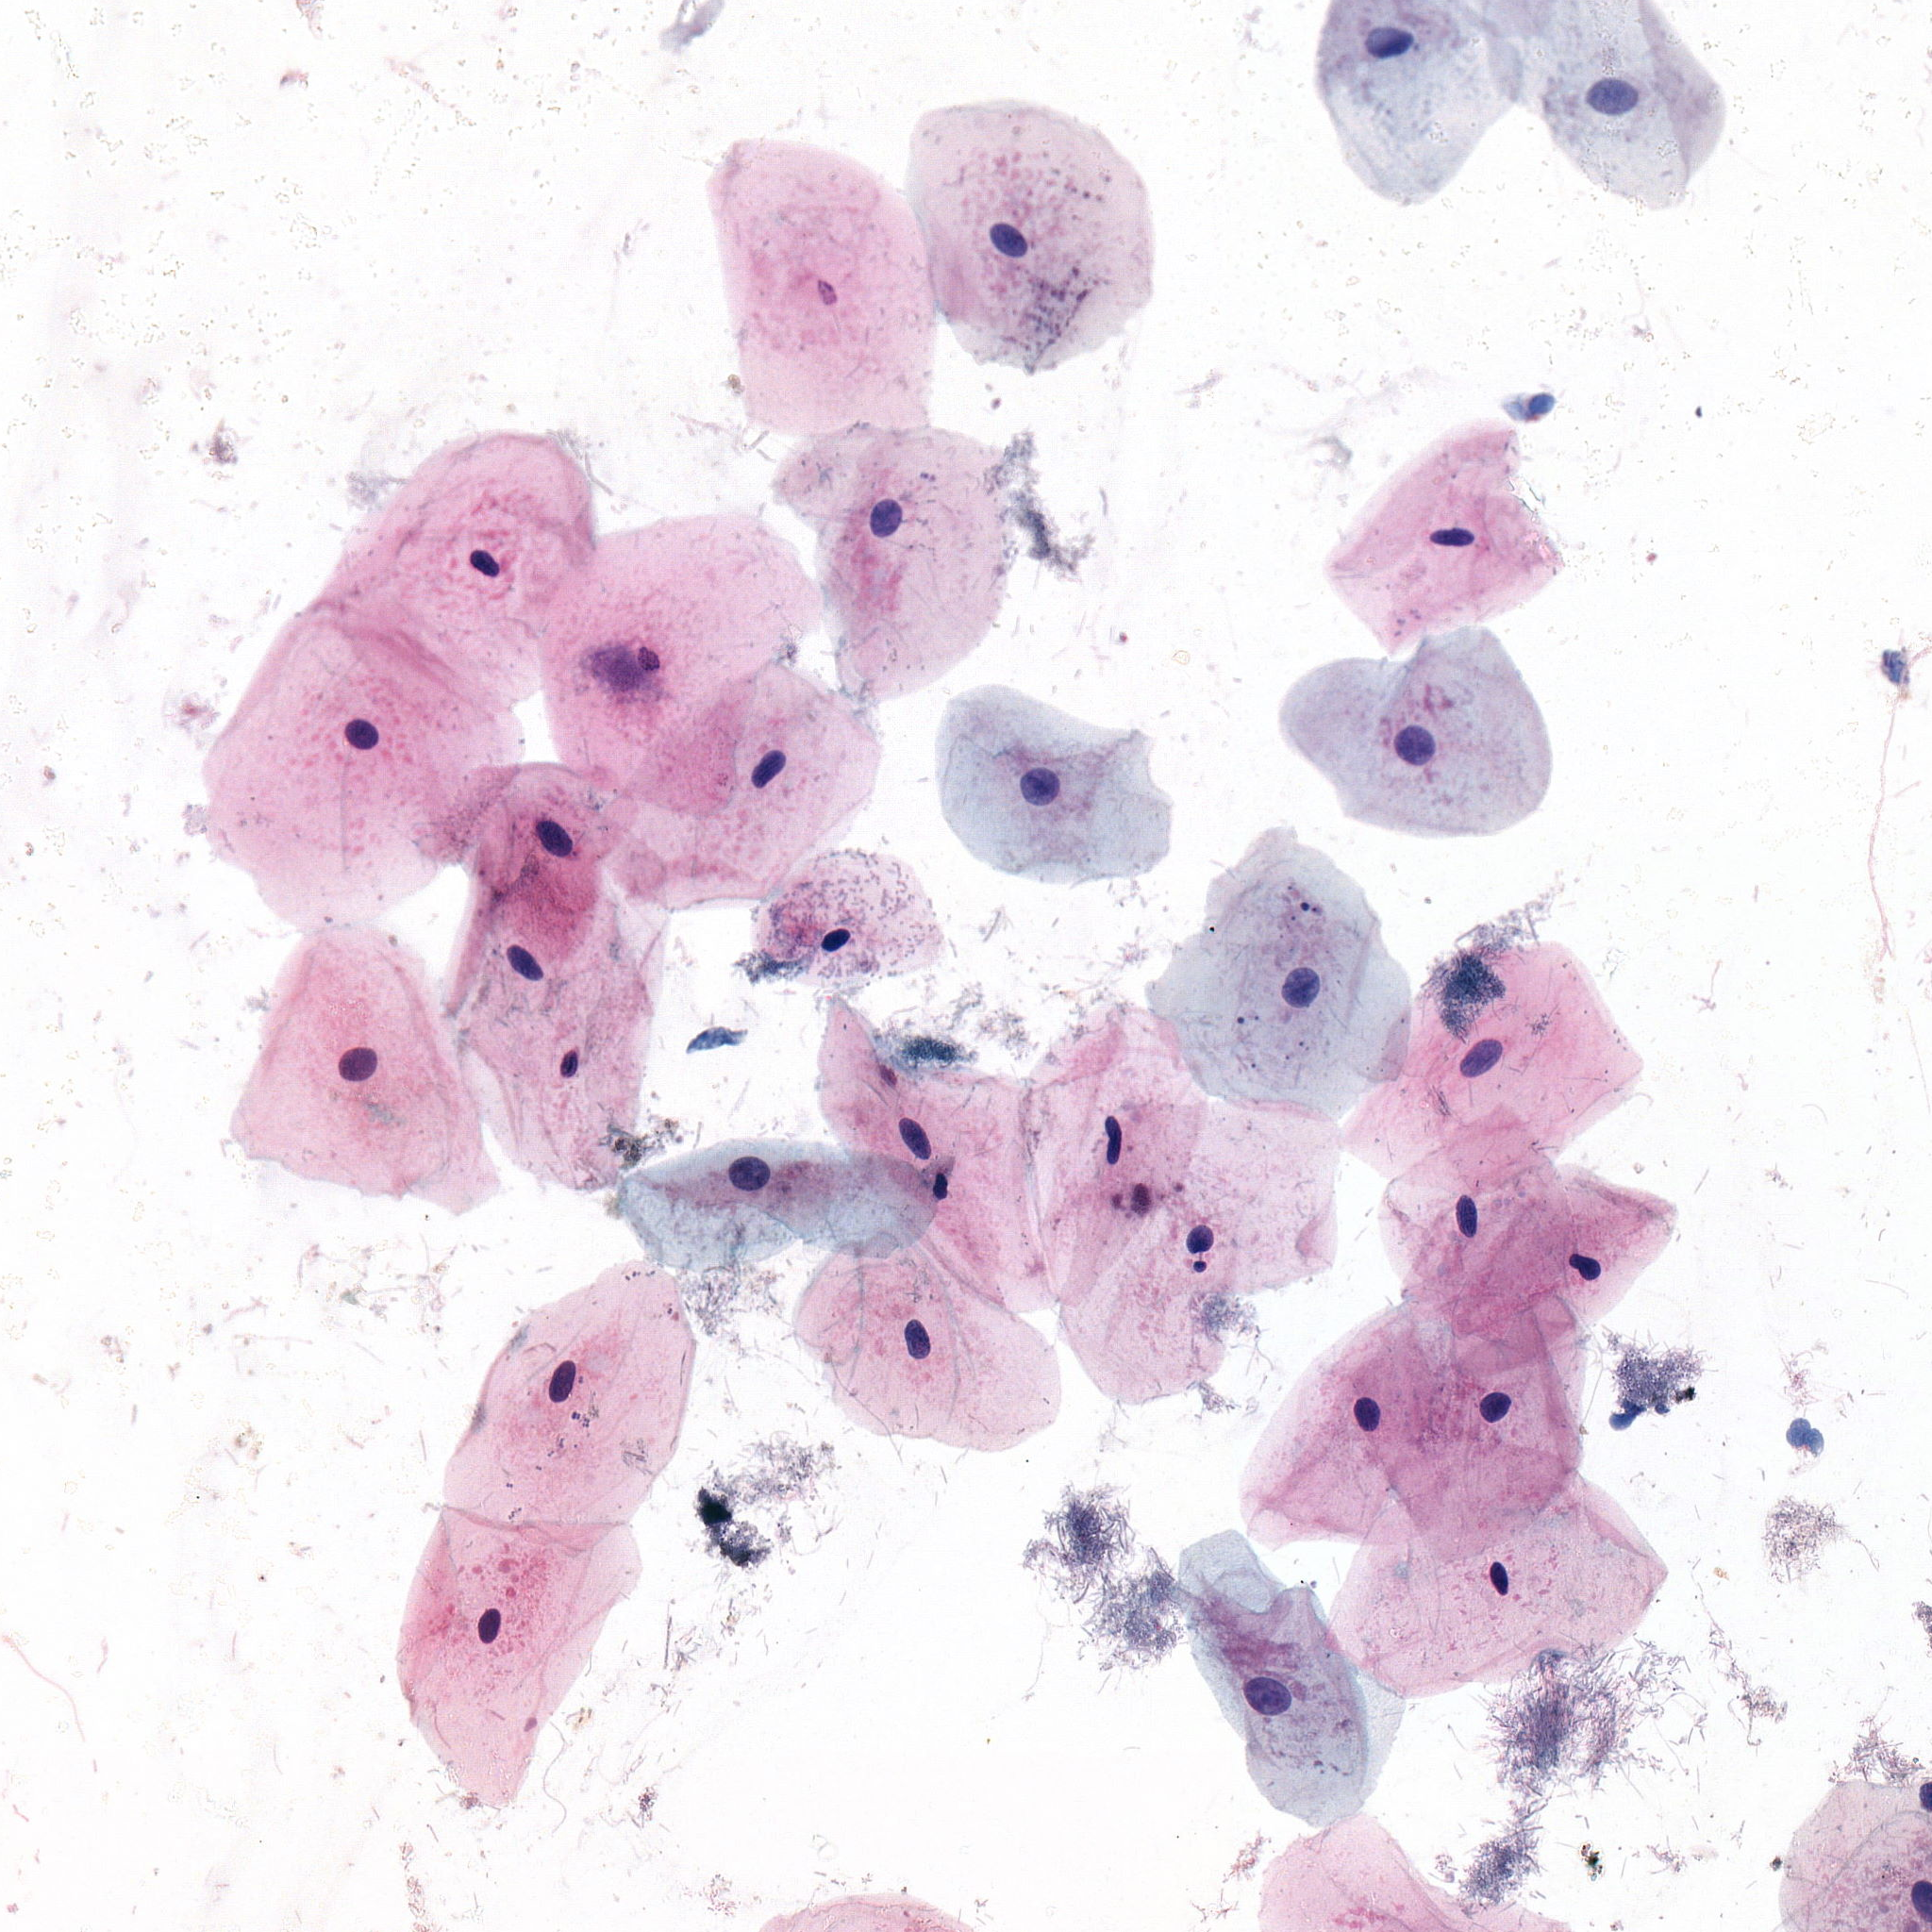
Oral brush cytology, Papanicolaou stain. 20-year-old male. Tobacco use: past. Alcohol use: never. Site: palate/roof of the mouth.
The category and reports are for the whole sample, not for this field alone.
The sample was graded category I on a scale from I to IV: normal or benign squamous epithelial cells, no cytological atypia.
First report, for the patient: Normal.
Second report, for this slide: NILM.
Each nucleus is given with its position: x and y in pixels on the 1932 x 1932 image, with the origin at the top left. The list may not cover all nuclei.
Nuclei: x=1389, y=43; x=1612, y=95; x=1007, y=240; x=827, y=292; x=885, y=518; x=1452, y=536; x=484, y=562; x=648, y=658; x=361, y=733; x=1414, y=745; x=768, y=768; x=1040, y=786; x=554, y=838; x=837, y=941; x=525, y=963; x=1300, y=987; x=1481, y=1058; x=568, y=1063; x=358, y=1064; x=1114, y=1131; x=914, y=1139; x=749, y=1174; x=1466, y=1215; x=1198, y=1241; x=1586, y=1266; x=917, y=1339; x=561, y=1381; x=1495, y=1407; x=1366, y=1414; x=1499, y=1578; x=489, y=1625; x=1267, y=1696